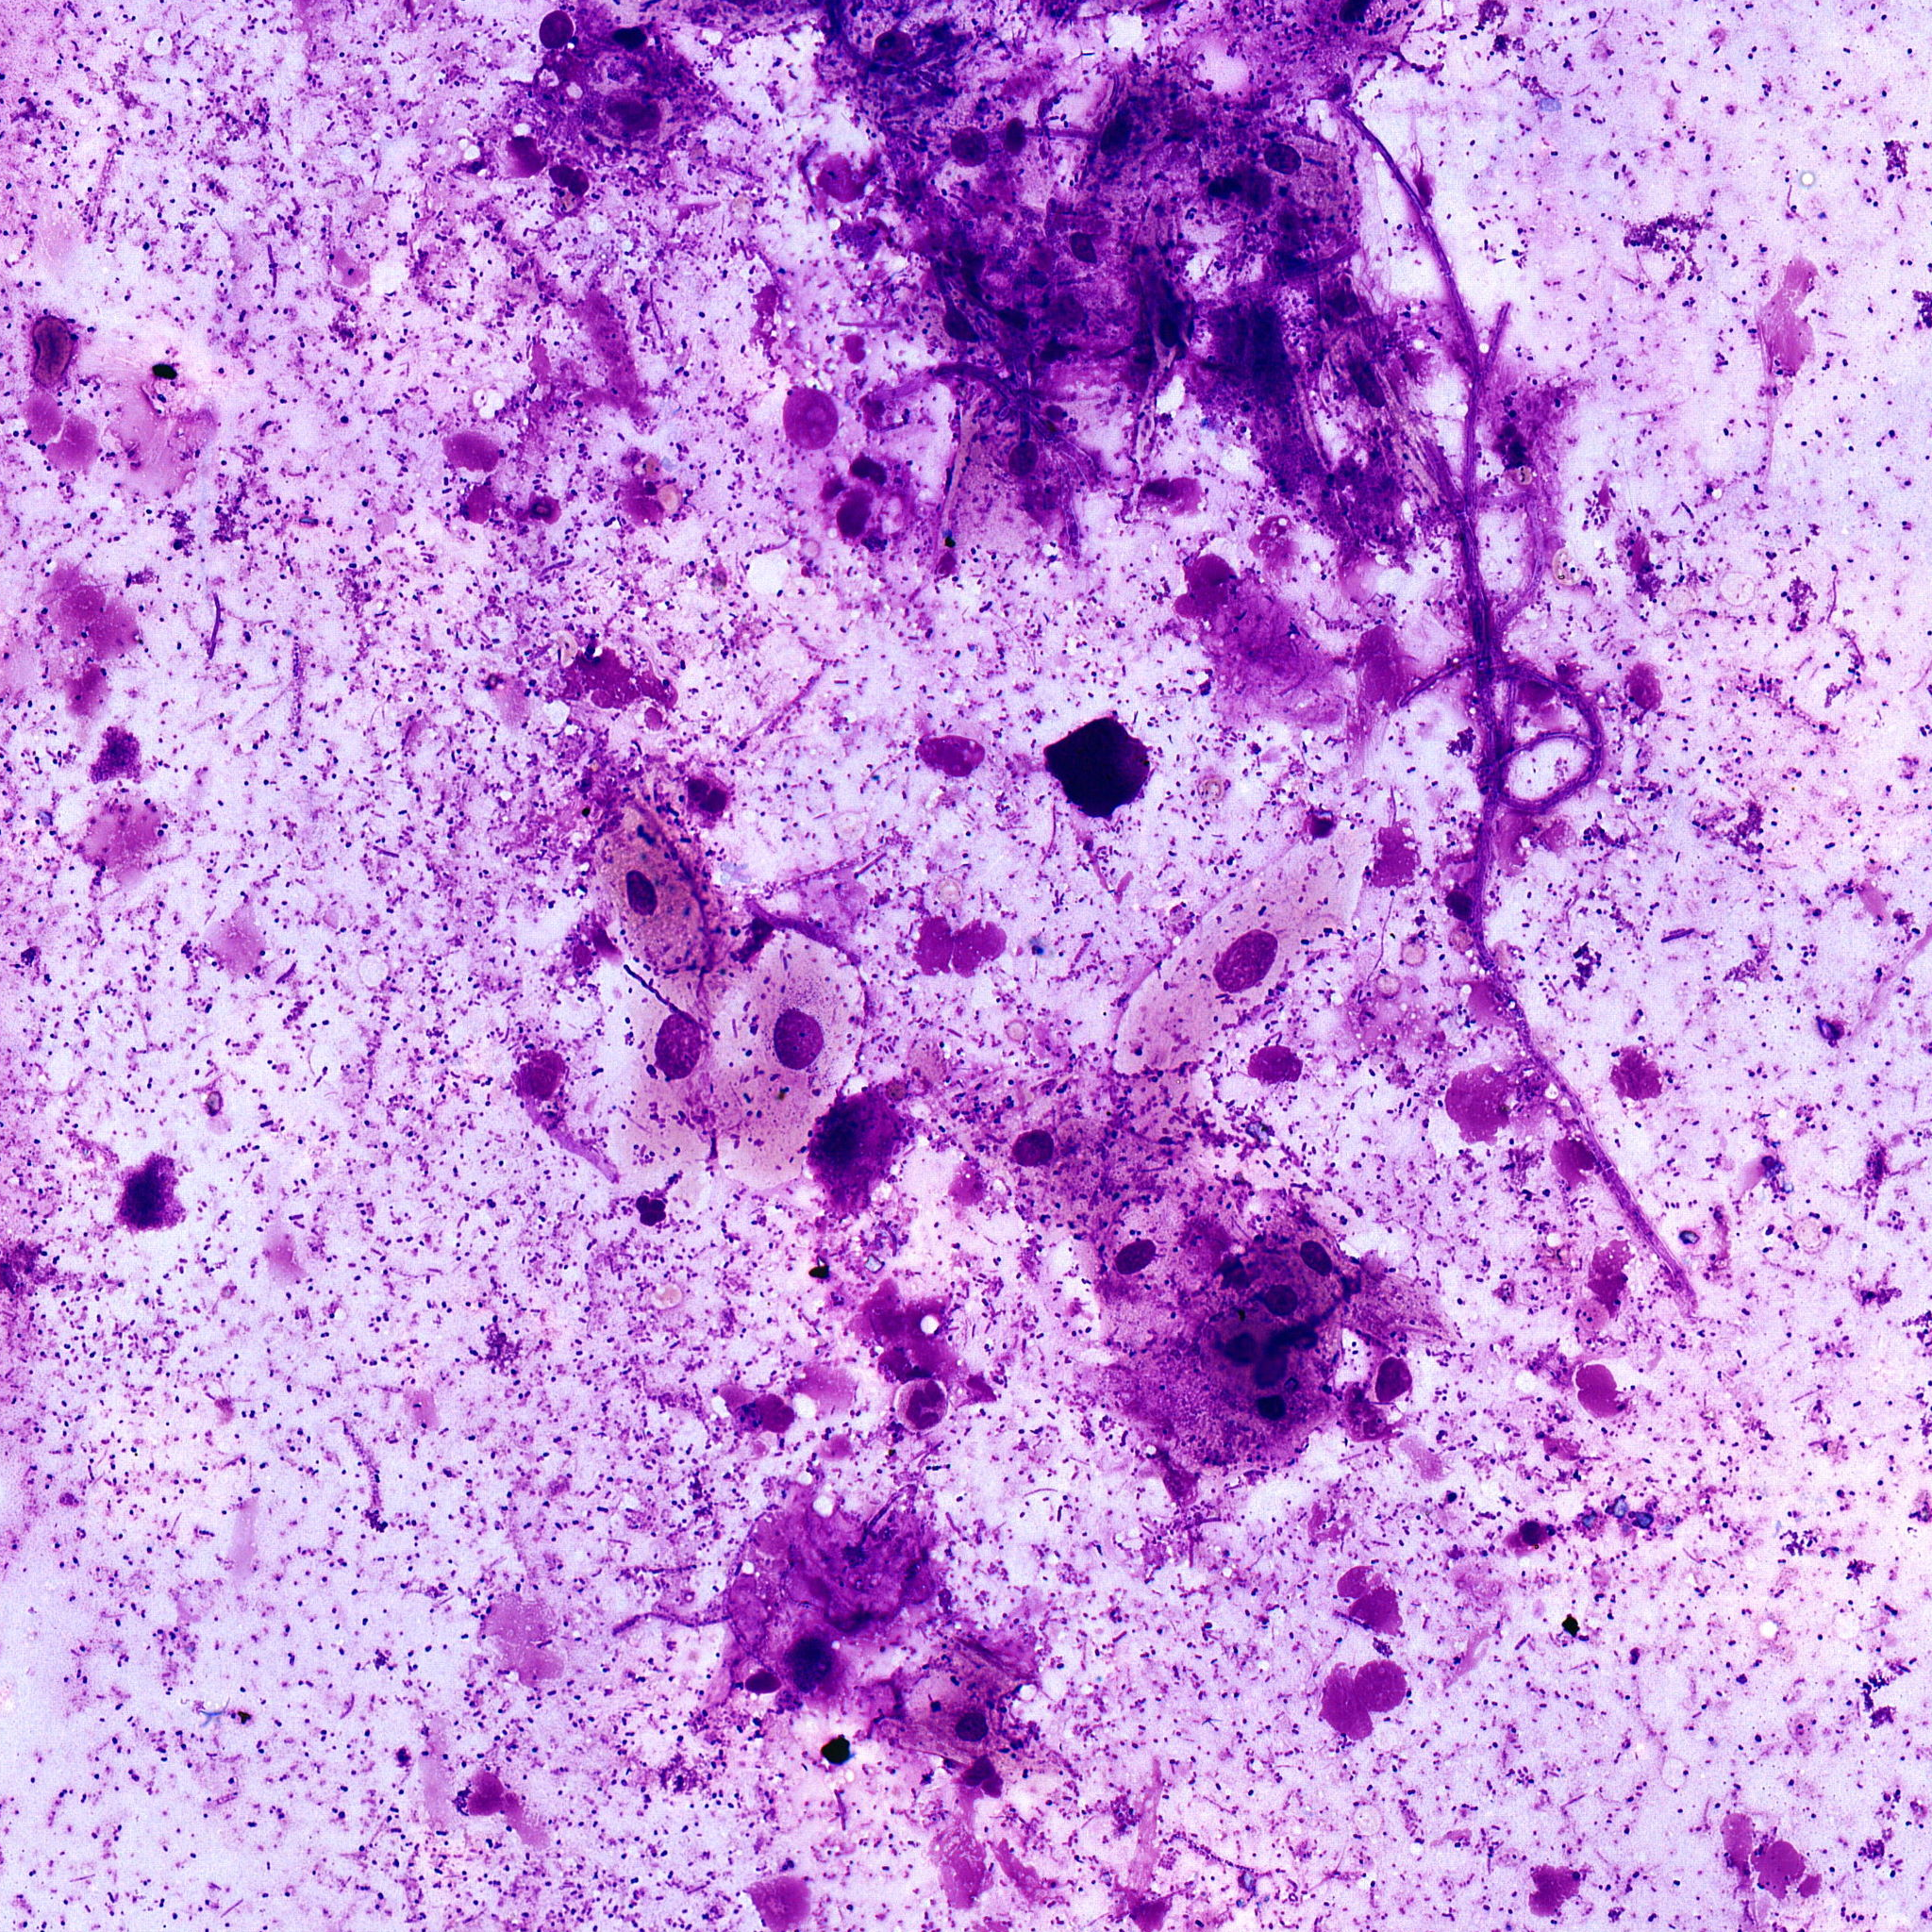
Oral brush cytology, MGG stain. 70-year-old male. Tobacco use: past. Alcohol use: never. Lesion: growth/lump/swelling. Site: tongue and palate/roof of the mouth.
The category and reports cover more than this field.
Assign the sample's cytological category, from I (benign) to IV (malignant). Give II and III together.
Category IV: malignant cells.
Original report on the patient: Squamous cell carcinoma.
Later read of this slide: Bizarre cells are present; SCC.
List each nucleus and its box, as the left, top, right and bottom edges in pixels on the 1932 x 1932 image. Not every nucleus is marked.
Nuclei: left=539, top=10, right=572, bottom=49; left=951, top=127, right=988, bottom=166; left=1264, top=143, right=1300, bottom=175; left=1071, top=233, right=1097, bottom=263; left=783, top=388, right=838, bottom=450; left=625, top=870, right=658, bottom=915; left=1215, top=929, right=1277, bottom=993; left=773, top=1008, right=824, bottom=1069; left=655, top=1011, right=701, bottom=1079; left=1012, top=1132, right=1054, bottom=1167; left=1114, top=1239, right=1157, bottom=1275; left=1300, top=1241, right=1333, bottom=1275; left=1265, top=1286, right=1296, bottom=1316; left=1375, top=1357, right=1412, bottom=1402; left=744, top=1671, right=780, bottom=1692; left=955, top=1712, right=988, bottom=1741